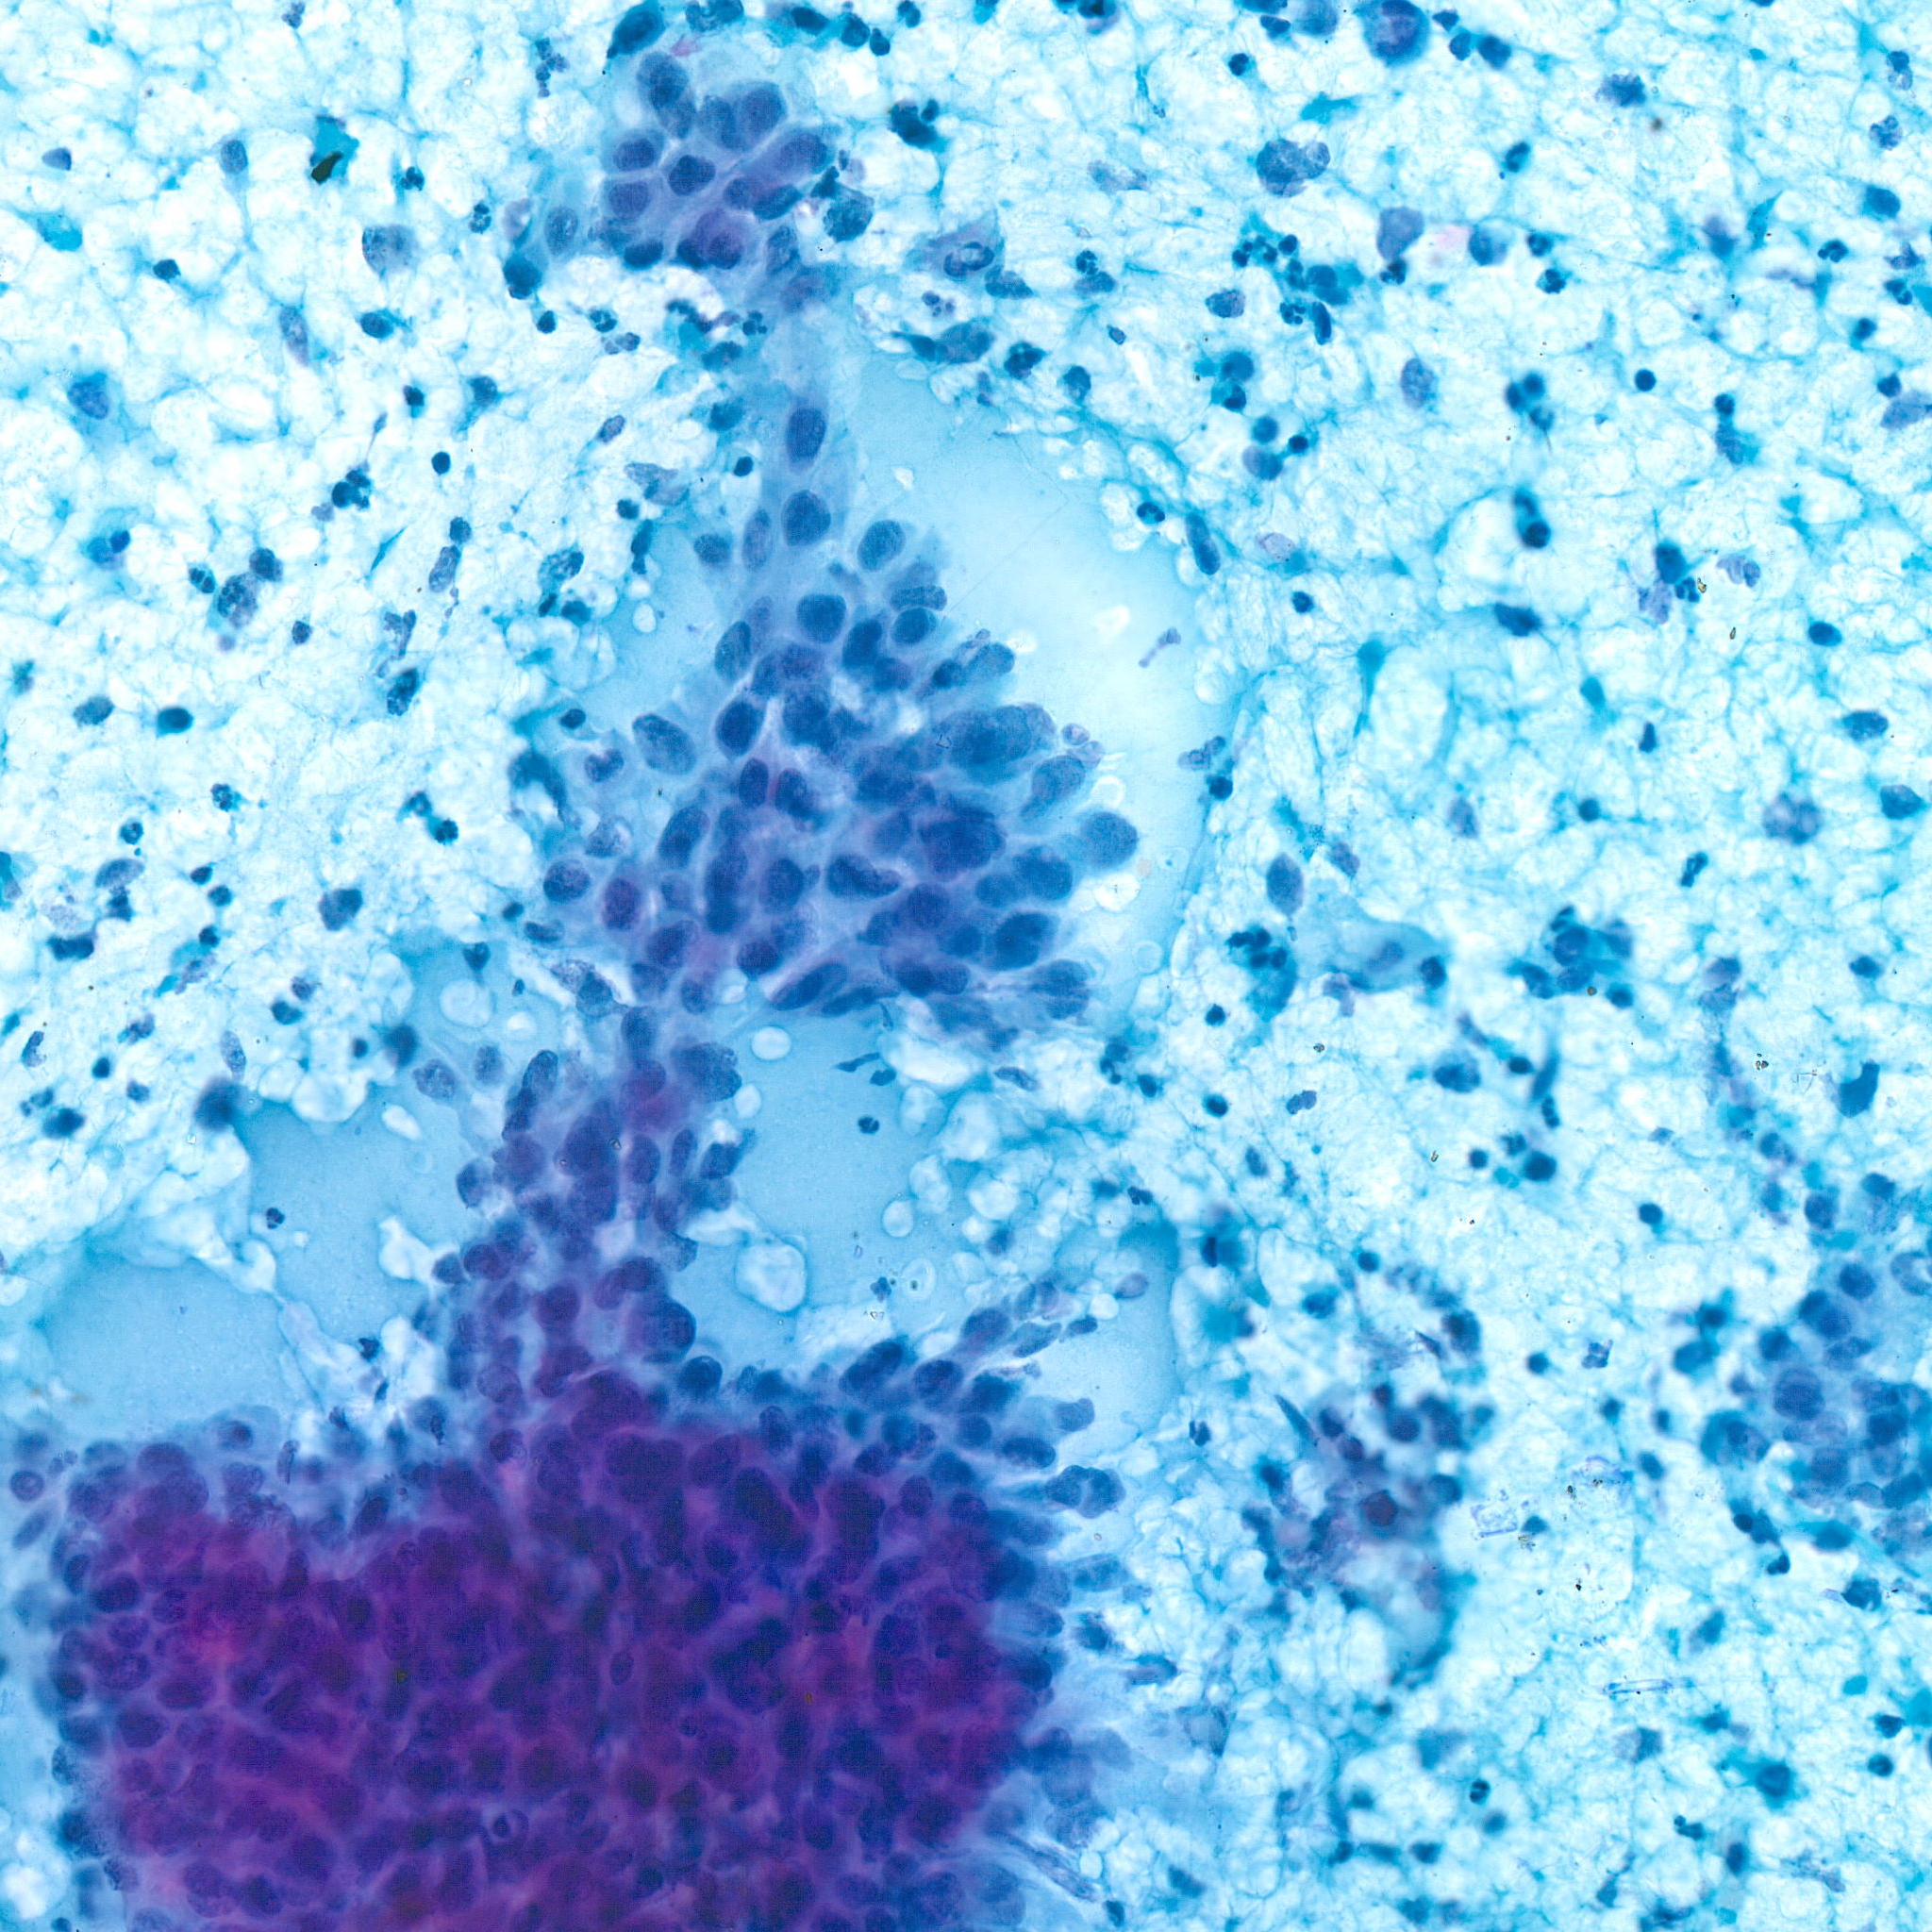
Cells brushed from the oral mucosa, Pap stain.
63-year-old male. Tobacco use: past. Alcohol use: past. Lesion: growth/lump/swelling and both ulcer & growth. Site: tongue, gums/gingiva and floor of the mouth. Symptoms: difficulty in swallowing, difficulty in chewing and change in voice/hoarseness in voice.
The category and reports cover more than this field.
Cytological category of the sample: IV of IV, malignant cells with marked atypia.
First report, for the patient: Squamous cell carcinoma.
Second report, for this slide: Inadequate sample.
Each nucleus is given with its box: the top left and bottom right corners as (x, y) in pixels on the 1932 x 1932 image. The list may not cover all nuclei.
Nuclei: (654, 65), (698, 136); (700, 99), (731, 141); (726, 92), (781, 147); (614, 135), (658, 170); (755, 137), (828, 180); (671, 156), (713, 194); (724, 179), (762, 211); (615, 184), (649, 219); (757, 183), (798, 220); (543, 207), (577, 257); (680, 212), (721, 265); (707, 230), (743, 268); (622, 239), (662, 268); (763, 228), (796, 278); (785, 272), (820, 310); (788, 411), (824, 460); (785, 491), (830, 543); (739, 508), (770, 574); (858, 520), (911, 570); (891, 587), (948, 609); (794, 595), (846, 645); (891, 609), (935, 646); (841, 621), (881, 671); (713, 624), (755, 686); (873, 658), (912, 691); (783, 687), (828, 730); (716, 699), (764, 759); (993, 708), (1028, 758); (944, 713), (995, 768); (632, 713), (697, 775); (736, 759), (770, 807); (1022, 756), (1085, 820); (774, 770), (812, 821); (872, 812), (909, 856); (660, 807), (708, 867); (1083, 813), (1138, 867); (922, 823), (1005, 881); (1017, 855), (1074, 896); (826, 857), (900, 896); (544, 860), (592, 903); (706, 839), (752, 930); (761, 860), (800, 914); (978, 875), (1022, 903); (608, 879), (638, 929); (910, 883), (949, 927); (860, 911), (897, 945); (938, 925), (980, 957); (995, 912), (1052, 972); (650, 919), (693, 968); (738, 944), (776, 978); (629, 963), (664, 995); (936, 963), (968, 995); (893, 966), (934, 998); (775, 965), (845, 1009); (680, 1041), (739, 1102); (625, 1062), (665, 1104); (558, 1100), (627, 1170); (672, 1130), (694, 1176); (704, 1145), (741, 1176); (627, 1137), (662, 1188); (494, 1142), (544, 1188); (573, 1173), (617, 1229); (432, 1251), (463, 1285); (623, 1261), (654, 1291); (1840, 1268), (1876, 1301); (595, 1267), (621, 1311); (540, 1283), (579, 1332); (1804, 1294), (1849, 1341); (630, 1301), (694, 1361); (1761, 1332), (1795, 1362); (555, 1347), (591, 1375); (573, 1371), (647, 1435); (1779, 1388), (1824, 1423); (1054, 1397), (1094, 1434); (1869, 1415), (1907, 1441); (761, 1410), (792, 1461); (1728, 1424), (1770, 1464); (488, 1429), (523, 1463); (1339, 1436), (1365, 1462); (854, 1445), (893, 1475); (690, 1442), (733, 1490); (1807, 1446), (1853, 1488); (603, 1436), (680, 1500); (9, 1469), (45, 1502); (435, 1458), (482, 1513); (1883, 1474), (1921, 1507); (160, 1468), (206, 1517); (731, 1470), (776, 1521); (898, 1476), (933, 1517); (793, 1480), (821, 1517); (1361, 1491), (1398, 1528); (349, 1497), (387, 1540); (133, 1513), (170, 1535); (311, 1514), (347, 1549); (826, 1481), (881, 1582); (761, 1503), (814, 1562); (417, 1526), (453, 1552); (286, 1551), (308, 1578); (869, 1556), (927, 1603); (92, 1575), (140, 1611); (151, 1593), (186, 1624); (219, 1564), (269, 1653); (675, 1580), (723, 1642); (343, 1593), (373, 1631); (108, 1618), (148, 1646); (159, 1628), (202, 1662); (609, 1650), (634, 1685); (97, 1653), (150, 1690); (309, 1646), (352, 1698); (158, 1680), (207, 1709); (118, 1711), (163, 1747); (780, 1701), (813, 1760); (178, 1715), (224, 1757); (915, 1731), (944, 1762); (230, 1731), (283, 1771); (705, 1738), (738, 1772); (117, 1761), (156, 1793); (620, 1763), (658, 1807); (147, 1763), (219, 1853); (575, 1822), (610, 1853); (296, 1834), (334, 1885); (387, 1864), (424, 1895); (186, 1864), (230, 1897); (243, 1879), (283, 1921)